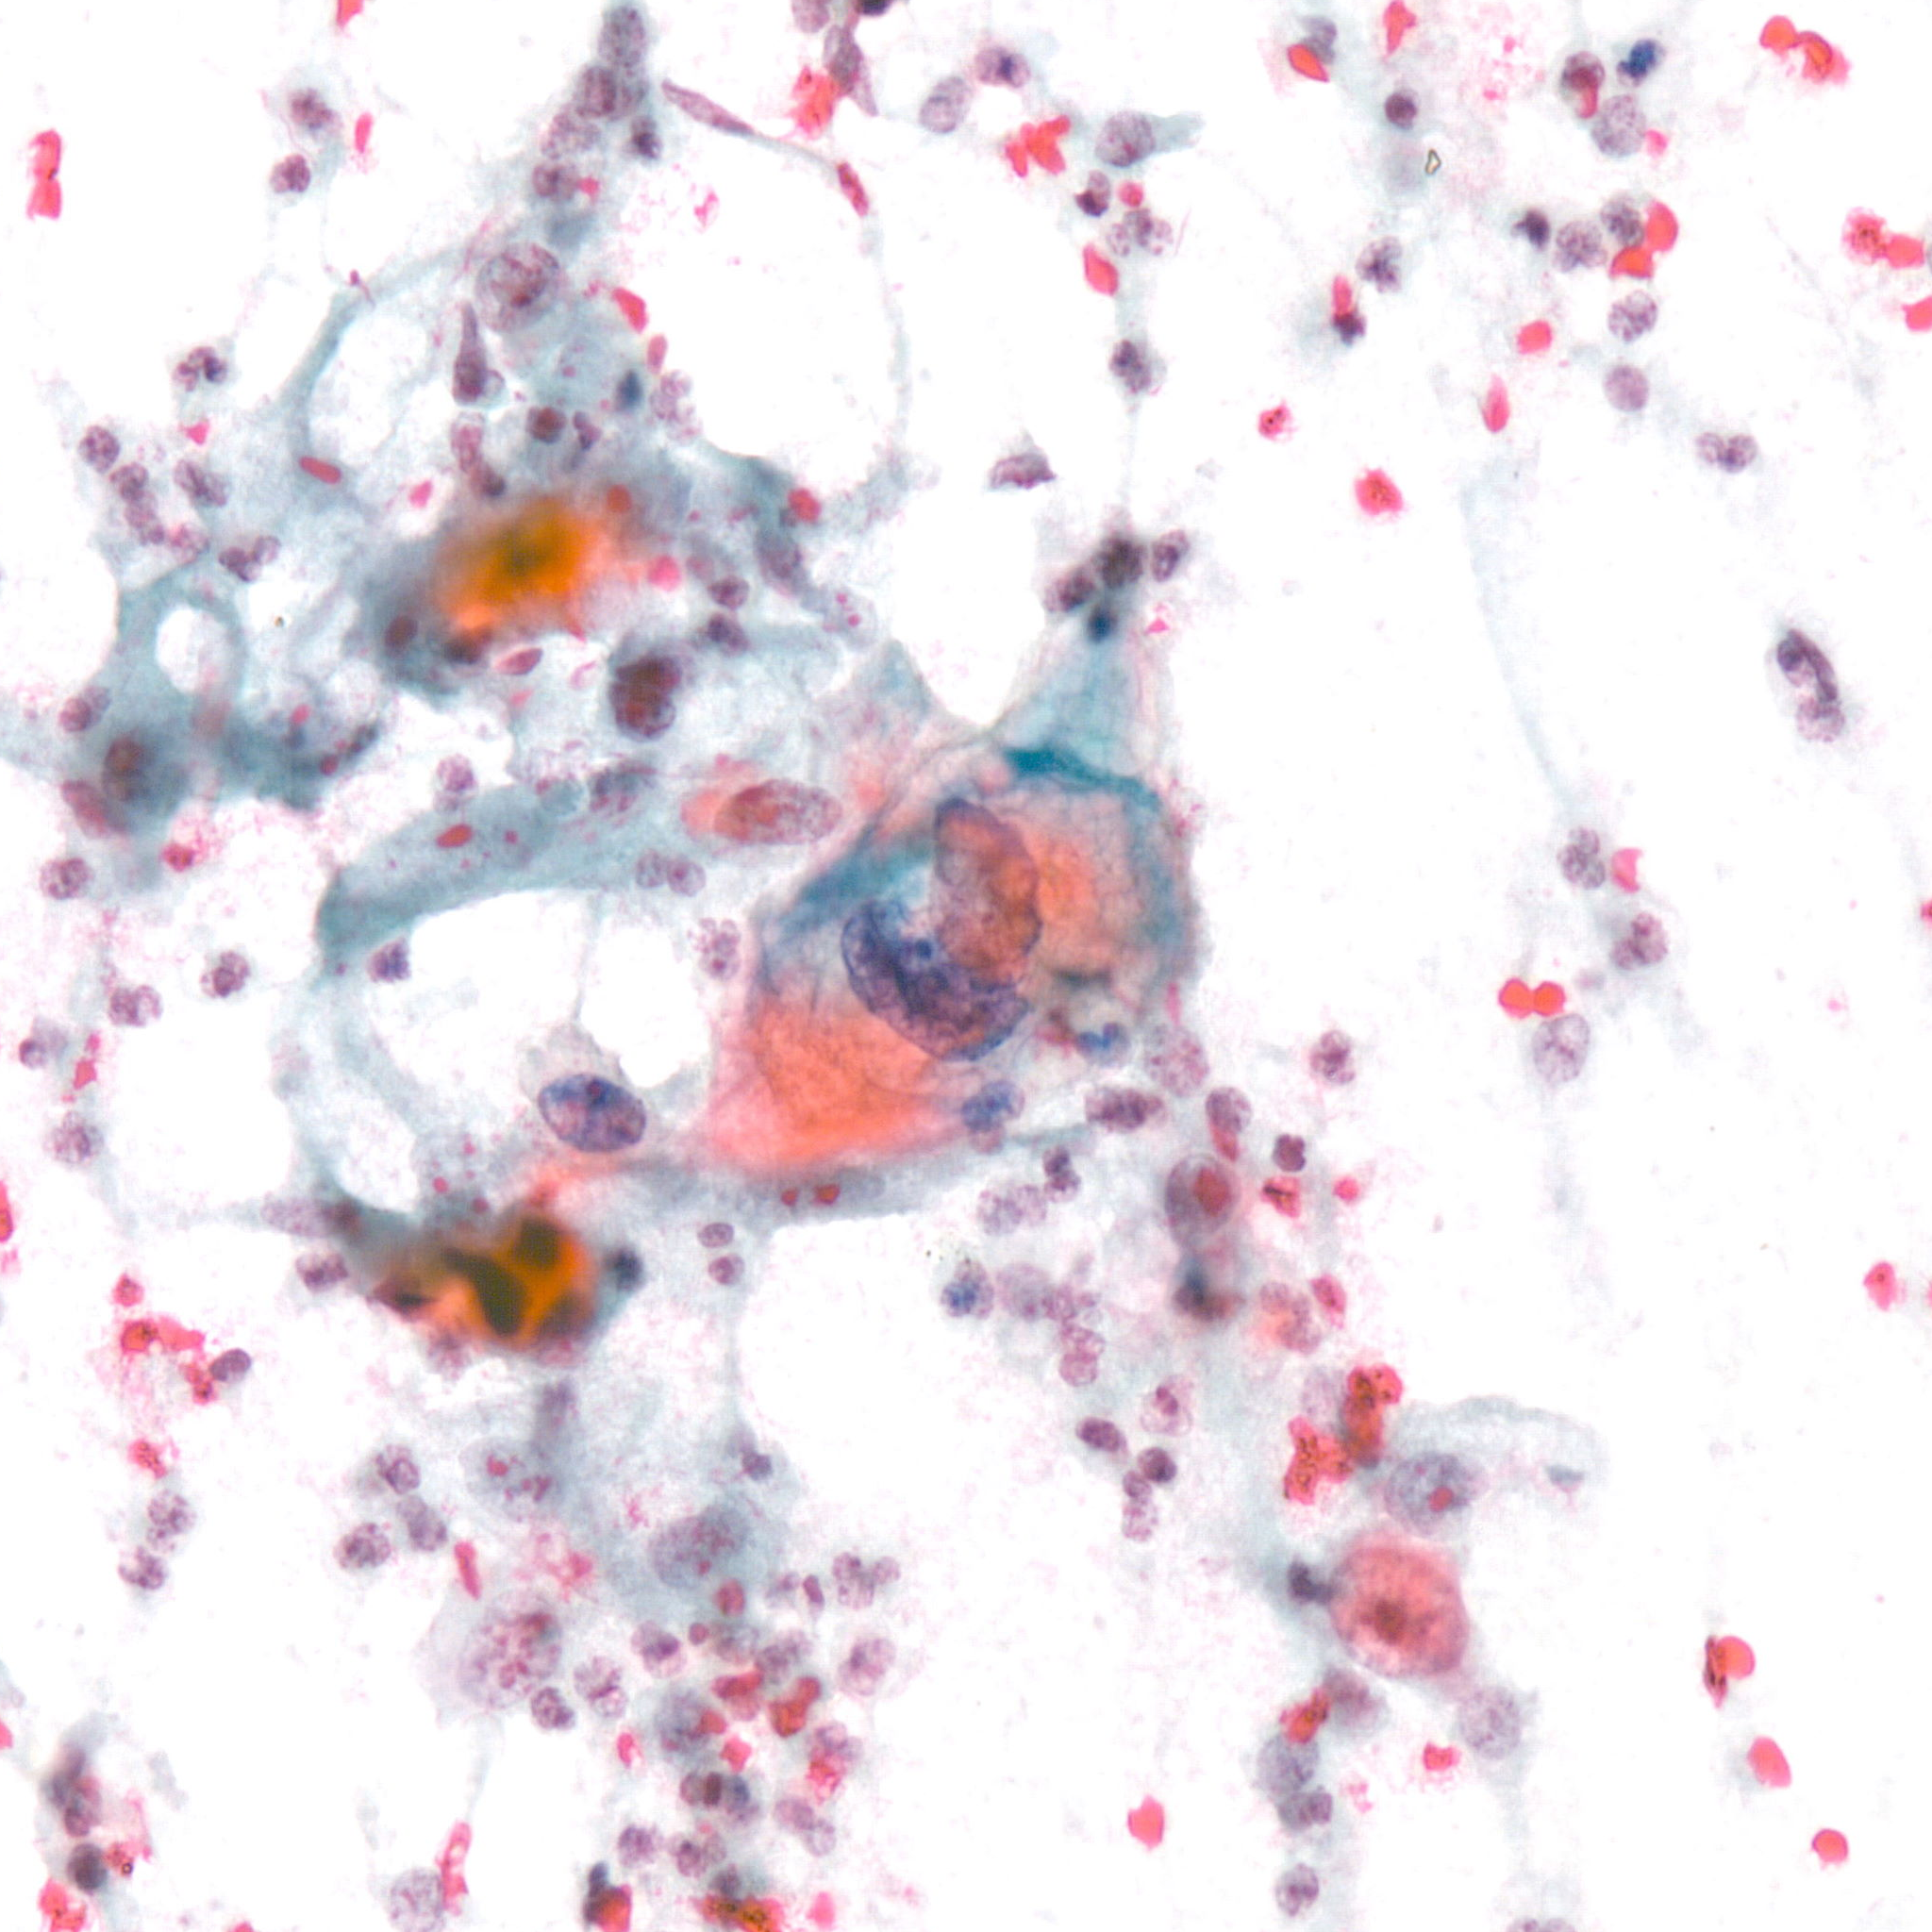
Brush smear from the mouth, Papanicolaou stain.
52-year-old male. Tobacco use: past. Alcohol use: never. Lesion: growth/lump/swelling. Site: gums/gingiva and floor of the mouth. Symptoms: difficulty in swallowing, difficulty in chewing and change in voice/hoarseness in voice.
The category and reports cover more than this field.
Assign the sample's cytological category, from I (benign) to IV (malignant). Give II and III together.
Category IV: malignant cells.
Original report on the patient: Squamous cell carcinoma.
Later read of this slide: Cell scant, binucleation, crumpled chromatin visible; SCC.
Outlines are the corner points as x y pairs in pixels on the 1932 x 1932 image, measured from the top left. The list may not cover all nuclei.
Nucleus at [482 275 483 310 490 323 500 332 512 332 525 327 553 307 563 291 563 277 553 260 540 248 530 244 515 244 499 251 487 264]
Nucleus at [728 838 759 847 788 847 811 843 824 839 837 826 840 822 840 807 830 795 802 782 766 782 750 786 735 793 724 805 720 810 720 815 716 819 717 829]
Nucleus at [933 905 934 926 945 952 955 963 991 984 1003 984 1021 977 1038 953 1041 943 1041 923 1034 900 1034 876 1027 851 1018 834 1009 824 964 800 950 800 941 804 939 810 940 852 936 867 936 899]
Nucleus at [844 937 842 968 855 991 867 1008 897 1032 923 1048 946 1058 976 1060 993 1053 1009 1039 1026 1007 1024 996 1011 990 989 987 974 982 933 960 928 955 925 945 913 941 881 925 874 915 867 911 858 912 851 918]
Nucleus at [540 1095 540 1108 549 1125 553 1127 558 1137 575 1149 588 1152 612 1151 629 1144 637 1139 641 1131 641 1111 635 1102 602 1078 592 1075 572 1075 553 1084]
Nucleus at [1385 1486 1385 1502 1390 1517 1397 1527 1413 1538 1426 1542 1448 1542 1456 1540 1467 1530 1473 1510 1473 1491 1470 1480 1457 1464 1443 1453 1424 1453 1407 1459 1391 1473]
Nucleus at [1332 1571 1332 1597 1335 1607 1335 1621 1348 1643 1360 1657 1390 1672 1419 1678 1439 1677 1450 1673 1458 1665 1467 1650 1467 1623 1453 1591 1442 1577 1421 1558 1392 1545 1361 1545 1342 1555]